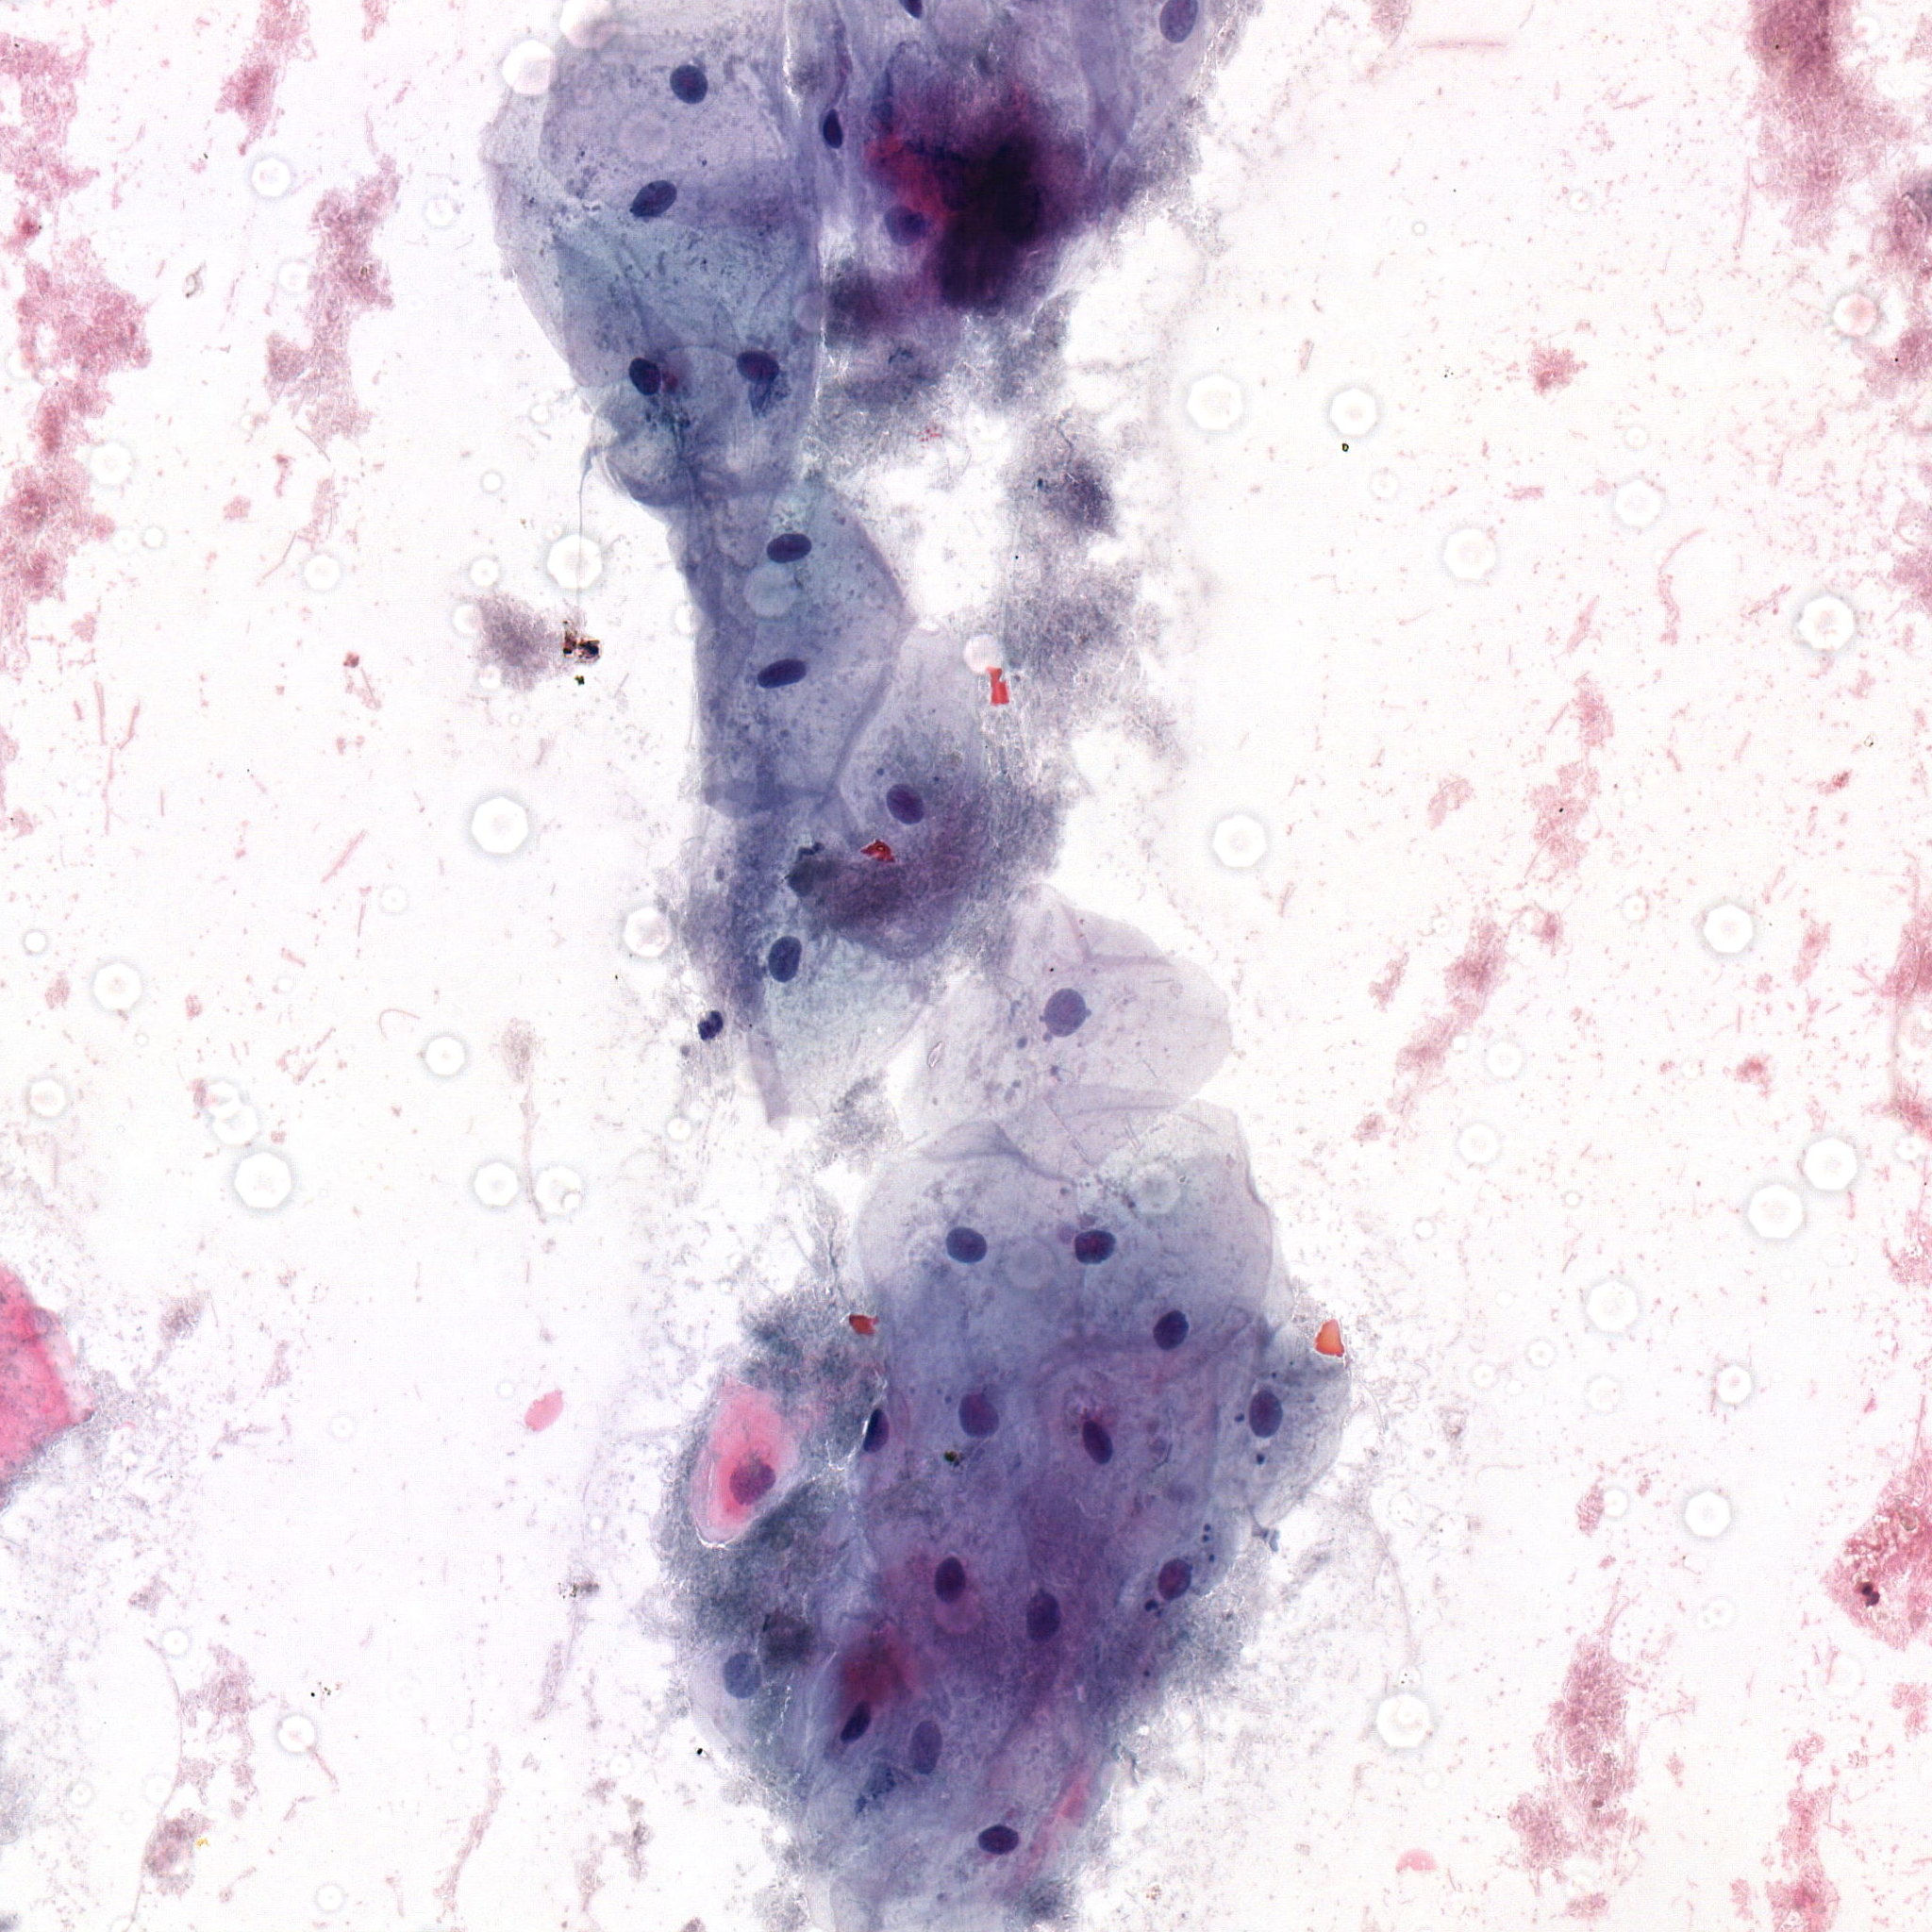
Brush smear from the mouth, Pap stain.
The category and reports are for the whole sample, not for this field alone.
Sample category II or III (scale I to IV): changes from mild to suspicious, short of a definite malignant diagnosis.
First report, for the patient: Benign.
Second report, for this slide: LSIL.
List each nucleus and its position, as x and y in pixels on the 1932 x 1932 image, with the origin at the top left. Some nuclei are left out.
Nuclei: x=911, y=8; x=1179, y=22; x=688, y=84; x=833, y=129; x=654, y=199; x=905, y=225; x=758, y=368; x=644, y=377; x=789, y=548; x=782, y=674; x=905, y=804; x=784, y=960; x=1064, y=1012; x=967, y=1245; x=1095, y=1247; x=1171, y=1331; x=1266, y=1414; x=979, y=1415; x=876, y=1431; x=1098, y=1442; x=753, y=1483; x=1175, y=1580; x=950, y=1580; x=1044, y=1616; x=743, y=1676; x=856, y=1723; x=925, y=1747; x=999, y=1840